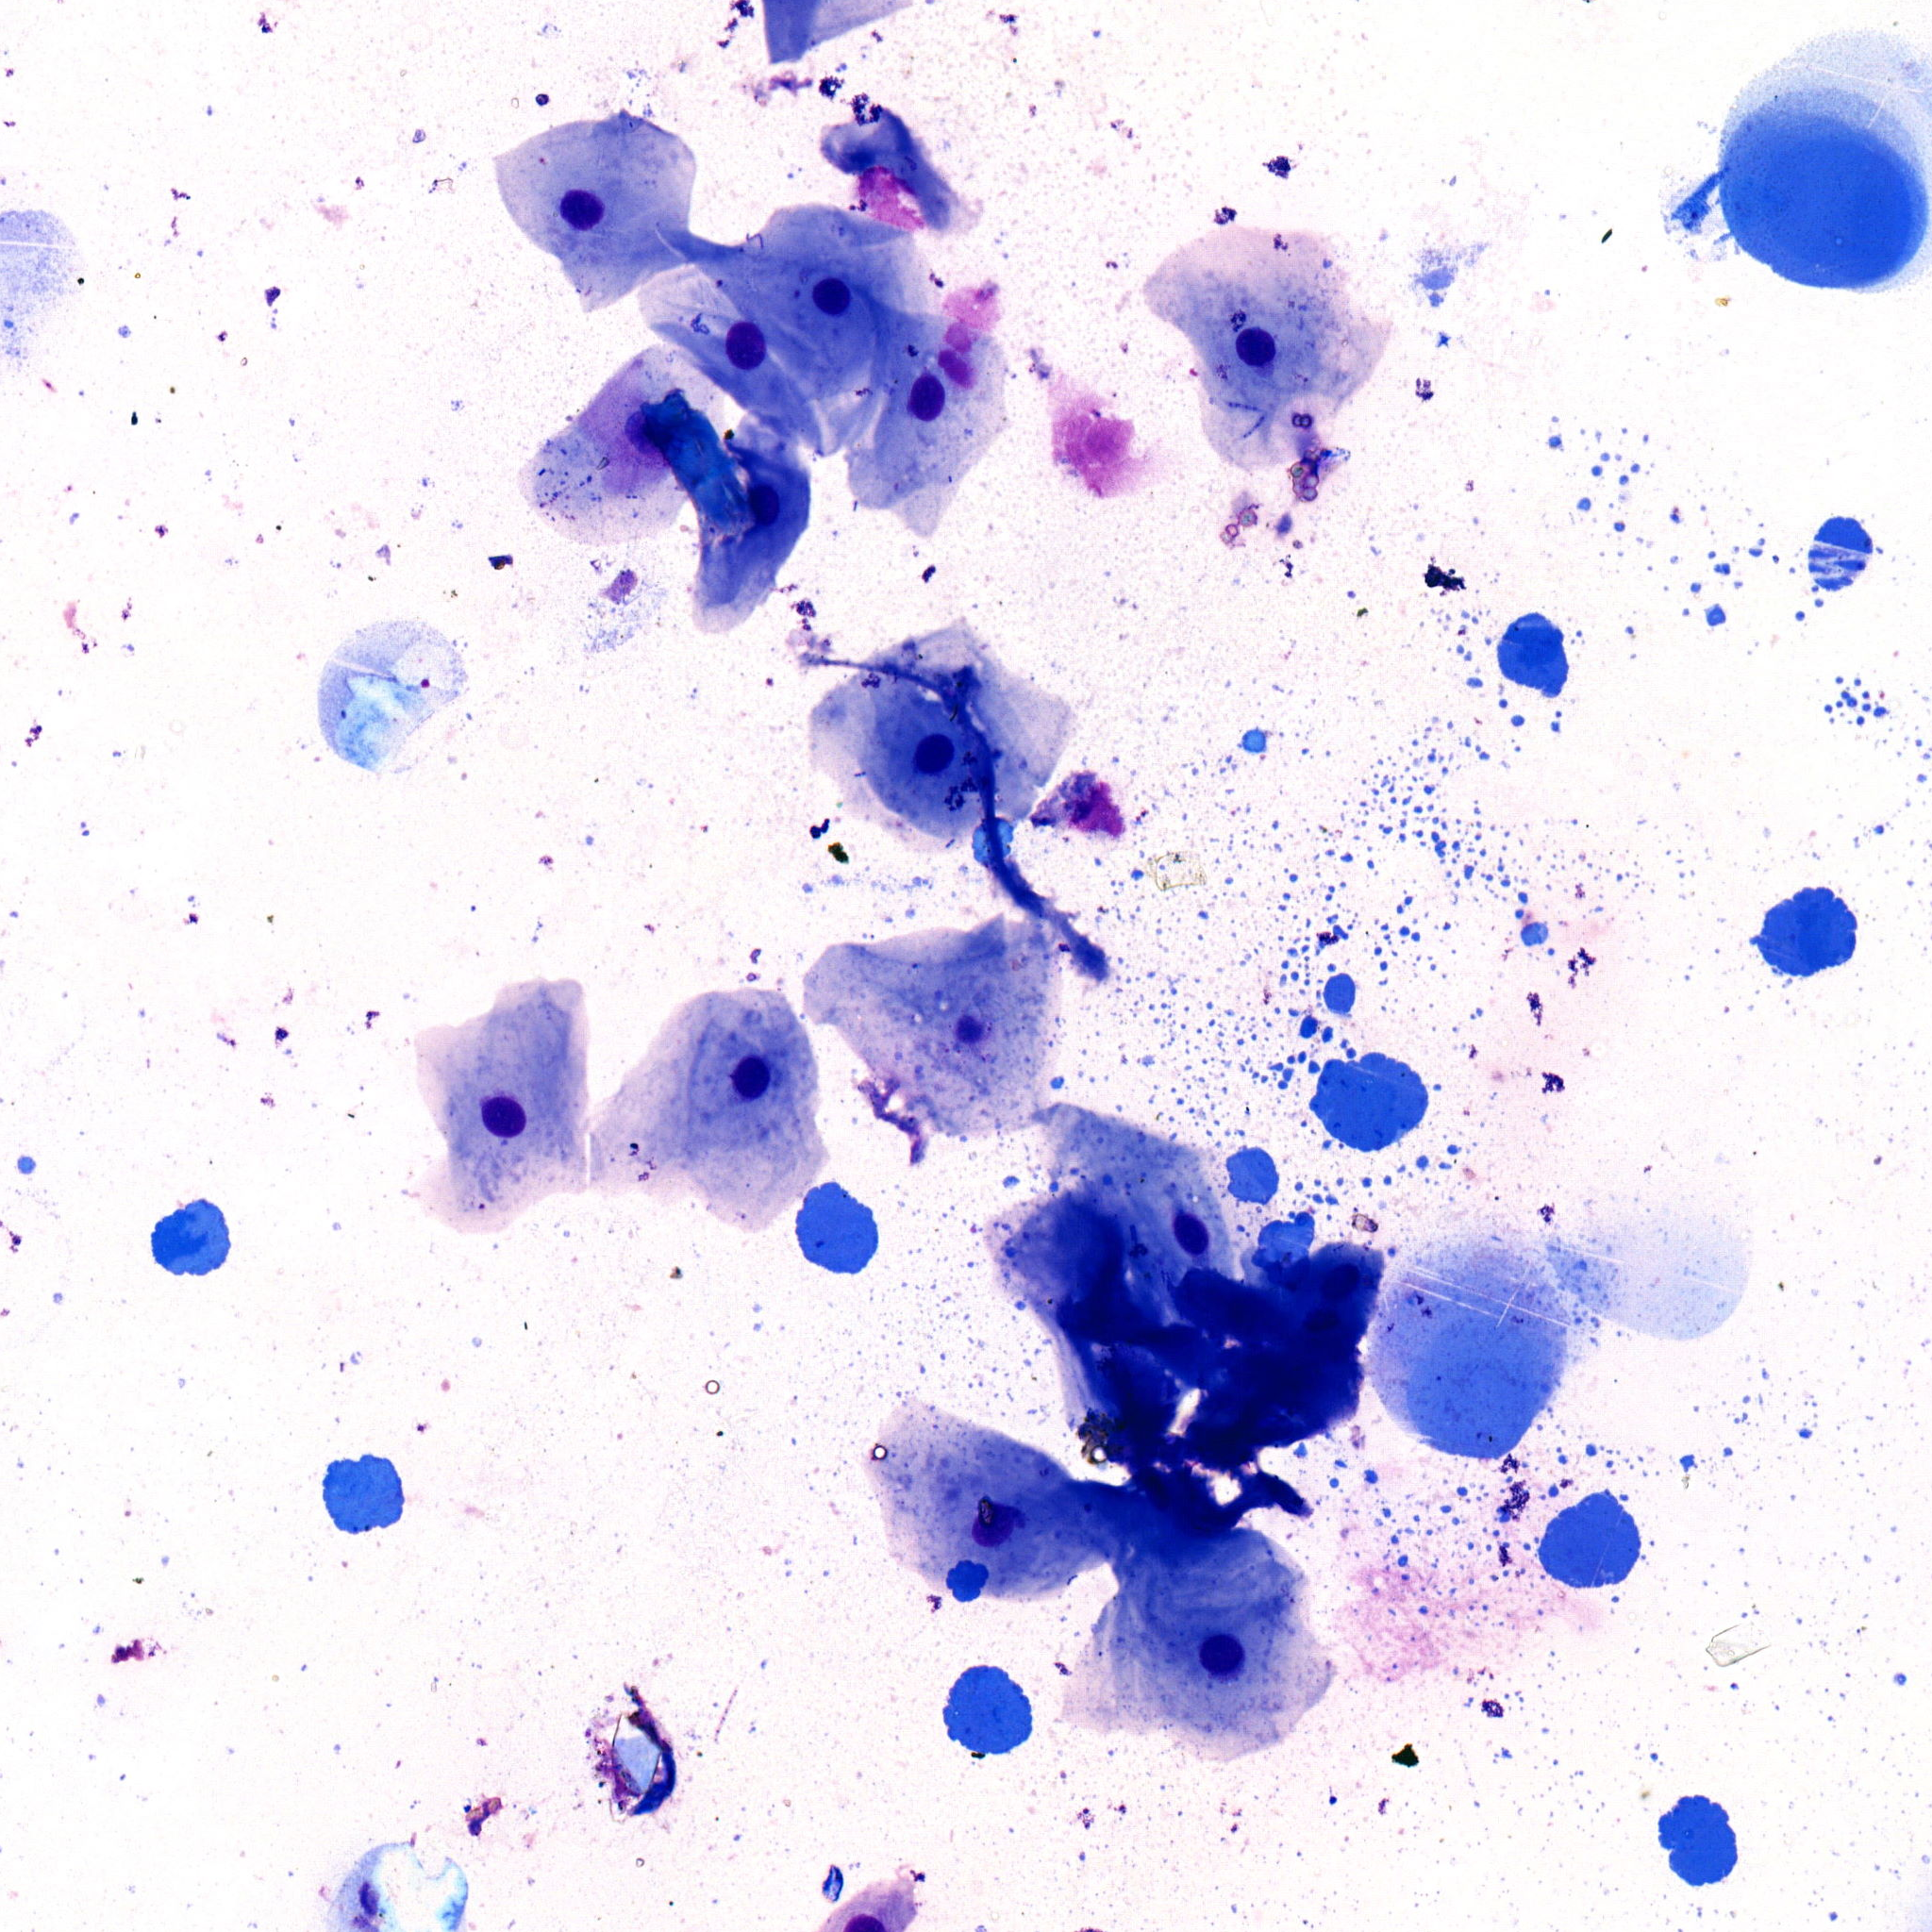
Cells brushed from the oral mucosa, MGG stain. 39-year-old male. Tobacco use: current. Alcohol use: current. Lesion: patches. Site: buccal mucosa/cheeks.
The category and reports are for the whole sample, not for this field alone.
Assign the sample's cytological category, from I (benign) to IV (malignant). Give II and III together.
Category I: benign squamous cells without atypia.
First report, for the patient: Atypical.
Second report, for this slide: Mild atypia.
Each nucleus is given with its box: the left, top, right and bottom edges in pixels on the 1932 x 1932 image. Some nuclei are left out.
Nuclei: left=559, top=190, right=603, bottom=230; left=812, top=277, right=851, bottom=315; left=725, top=322, right=766, bottom=369; left=1235, top=327, right=1275, bottom=366; left=907, top=369, right=944, bottom=420; left=624, top=410, right=661, bottom=456; left=747, top=482, right=779, bottom=525; left=911, top=734, right=953, bottom=774; left=955, top=1015, right=983, bottom=1042; left=731, top=1055, right=770, bottom=1097; left=481, top=1096, right=525, bottom=1137; left=1173, top=1209, right=1207, bottom=1256; left=972, top=1495, right=1024, bottom=1546; left=1199, top=1634, right=1244, bottom=1682